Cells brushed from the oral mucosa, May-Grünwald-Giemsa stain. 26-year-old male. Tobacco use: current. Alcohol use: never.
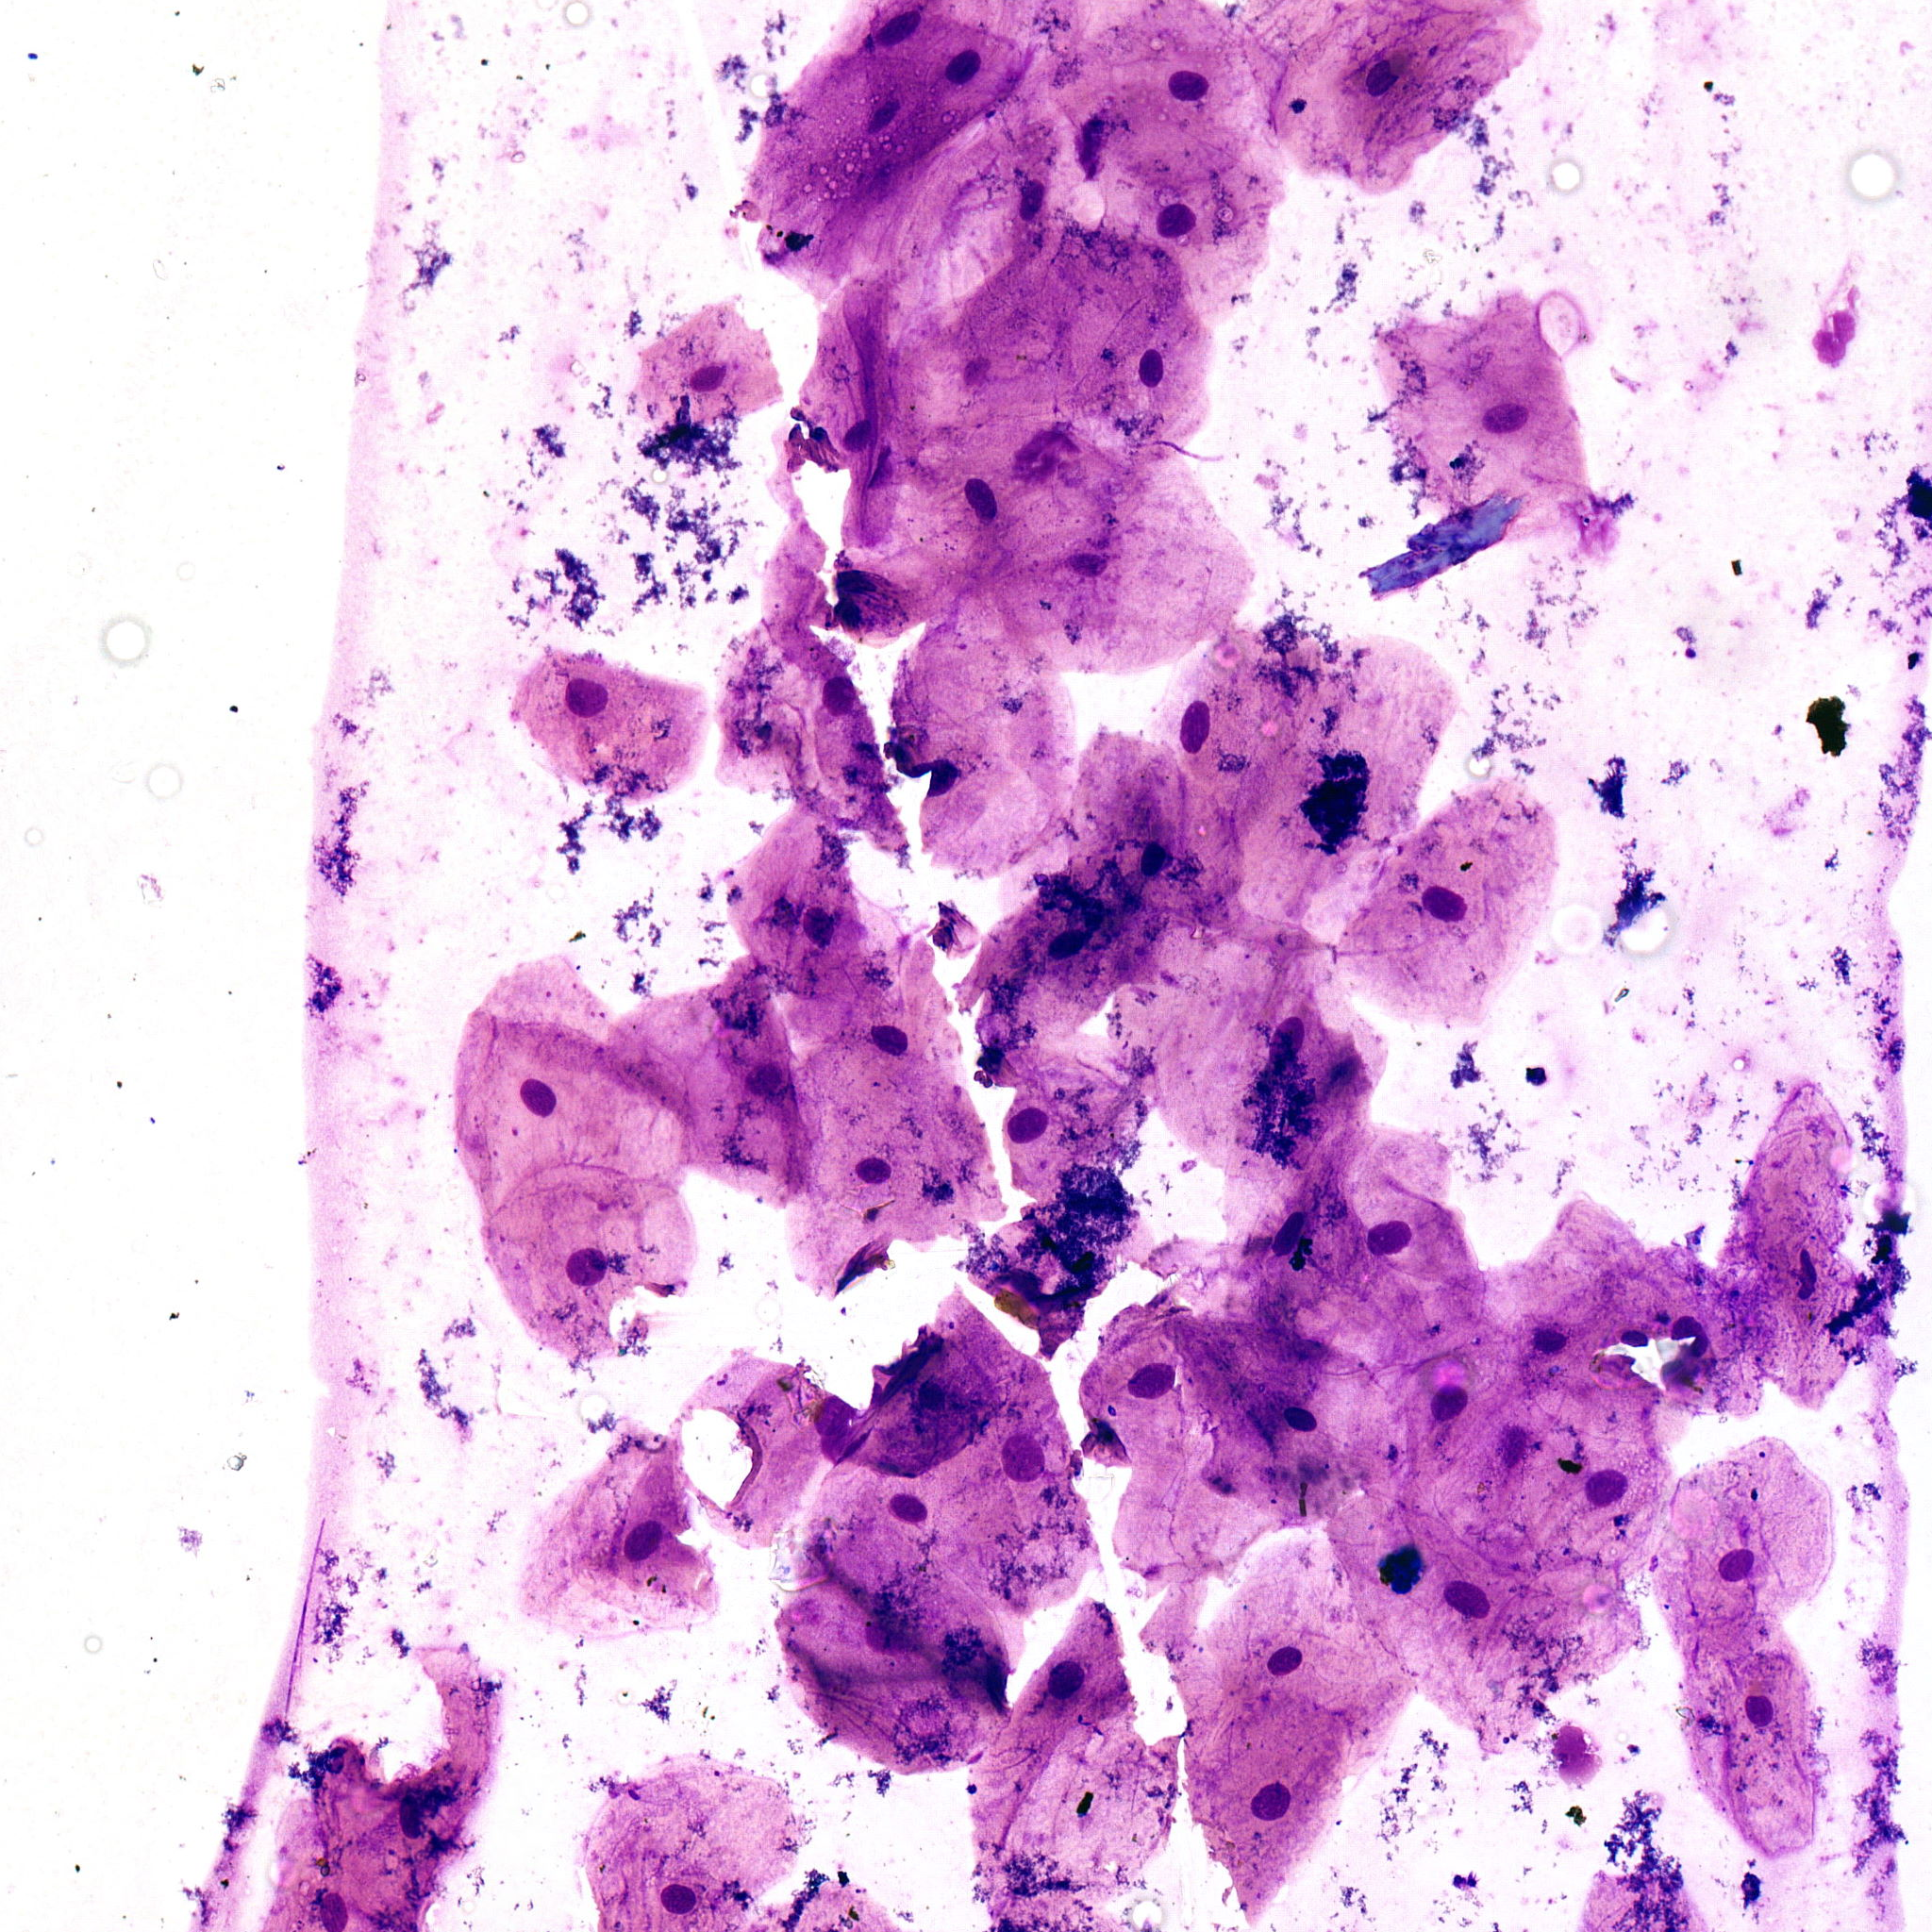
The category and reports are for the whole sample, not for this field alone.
Sample category I (scale I to IV): normal or benign squamous epithelial cells, no cytological atypia.
Original report on the patient: Normal.
Later read of this slide: NILM.
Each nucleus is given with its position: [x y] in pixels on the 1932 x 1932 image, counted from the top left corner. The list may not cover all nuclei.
Nuclei: [894 27]; [962 67]; [1382 78]; [1188 86]; [1032 200]; [1175 220]; [1150 368]; [708 378]; [1505 418]; [858 436]; [980 500]; [1087 565]; [840 695]; [586 697]; [1195 726]; [1154 859]; [1444 903]; [818 927]; [1066 945]; [889 1040]; [1287 1040]; [764 1081]; [538 1097]; [1029 1125]; [872 1170]; [1389 1238]; [588 1267]; [1808 1274]; [1549 1341]; [1151 1381]; [1449 1404]; [1300 1418]; [1514 1448]; [1023 1457]; [1606 1488]; [908 1508]; [644 1541]; [1735 1565]; [1466 1599]; [1285 1660]; [1066 1679]; [1759 1711]; [1271 1801]; [412 1815]; [678 1899]; [334 1911]